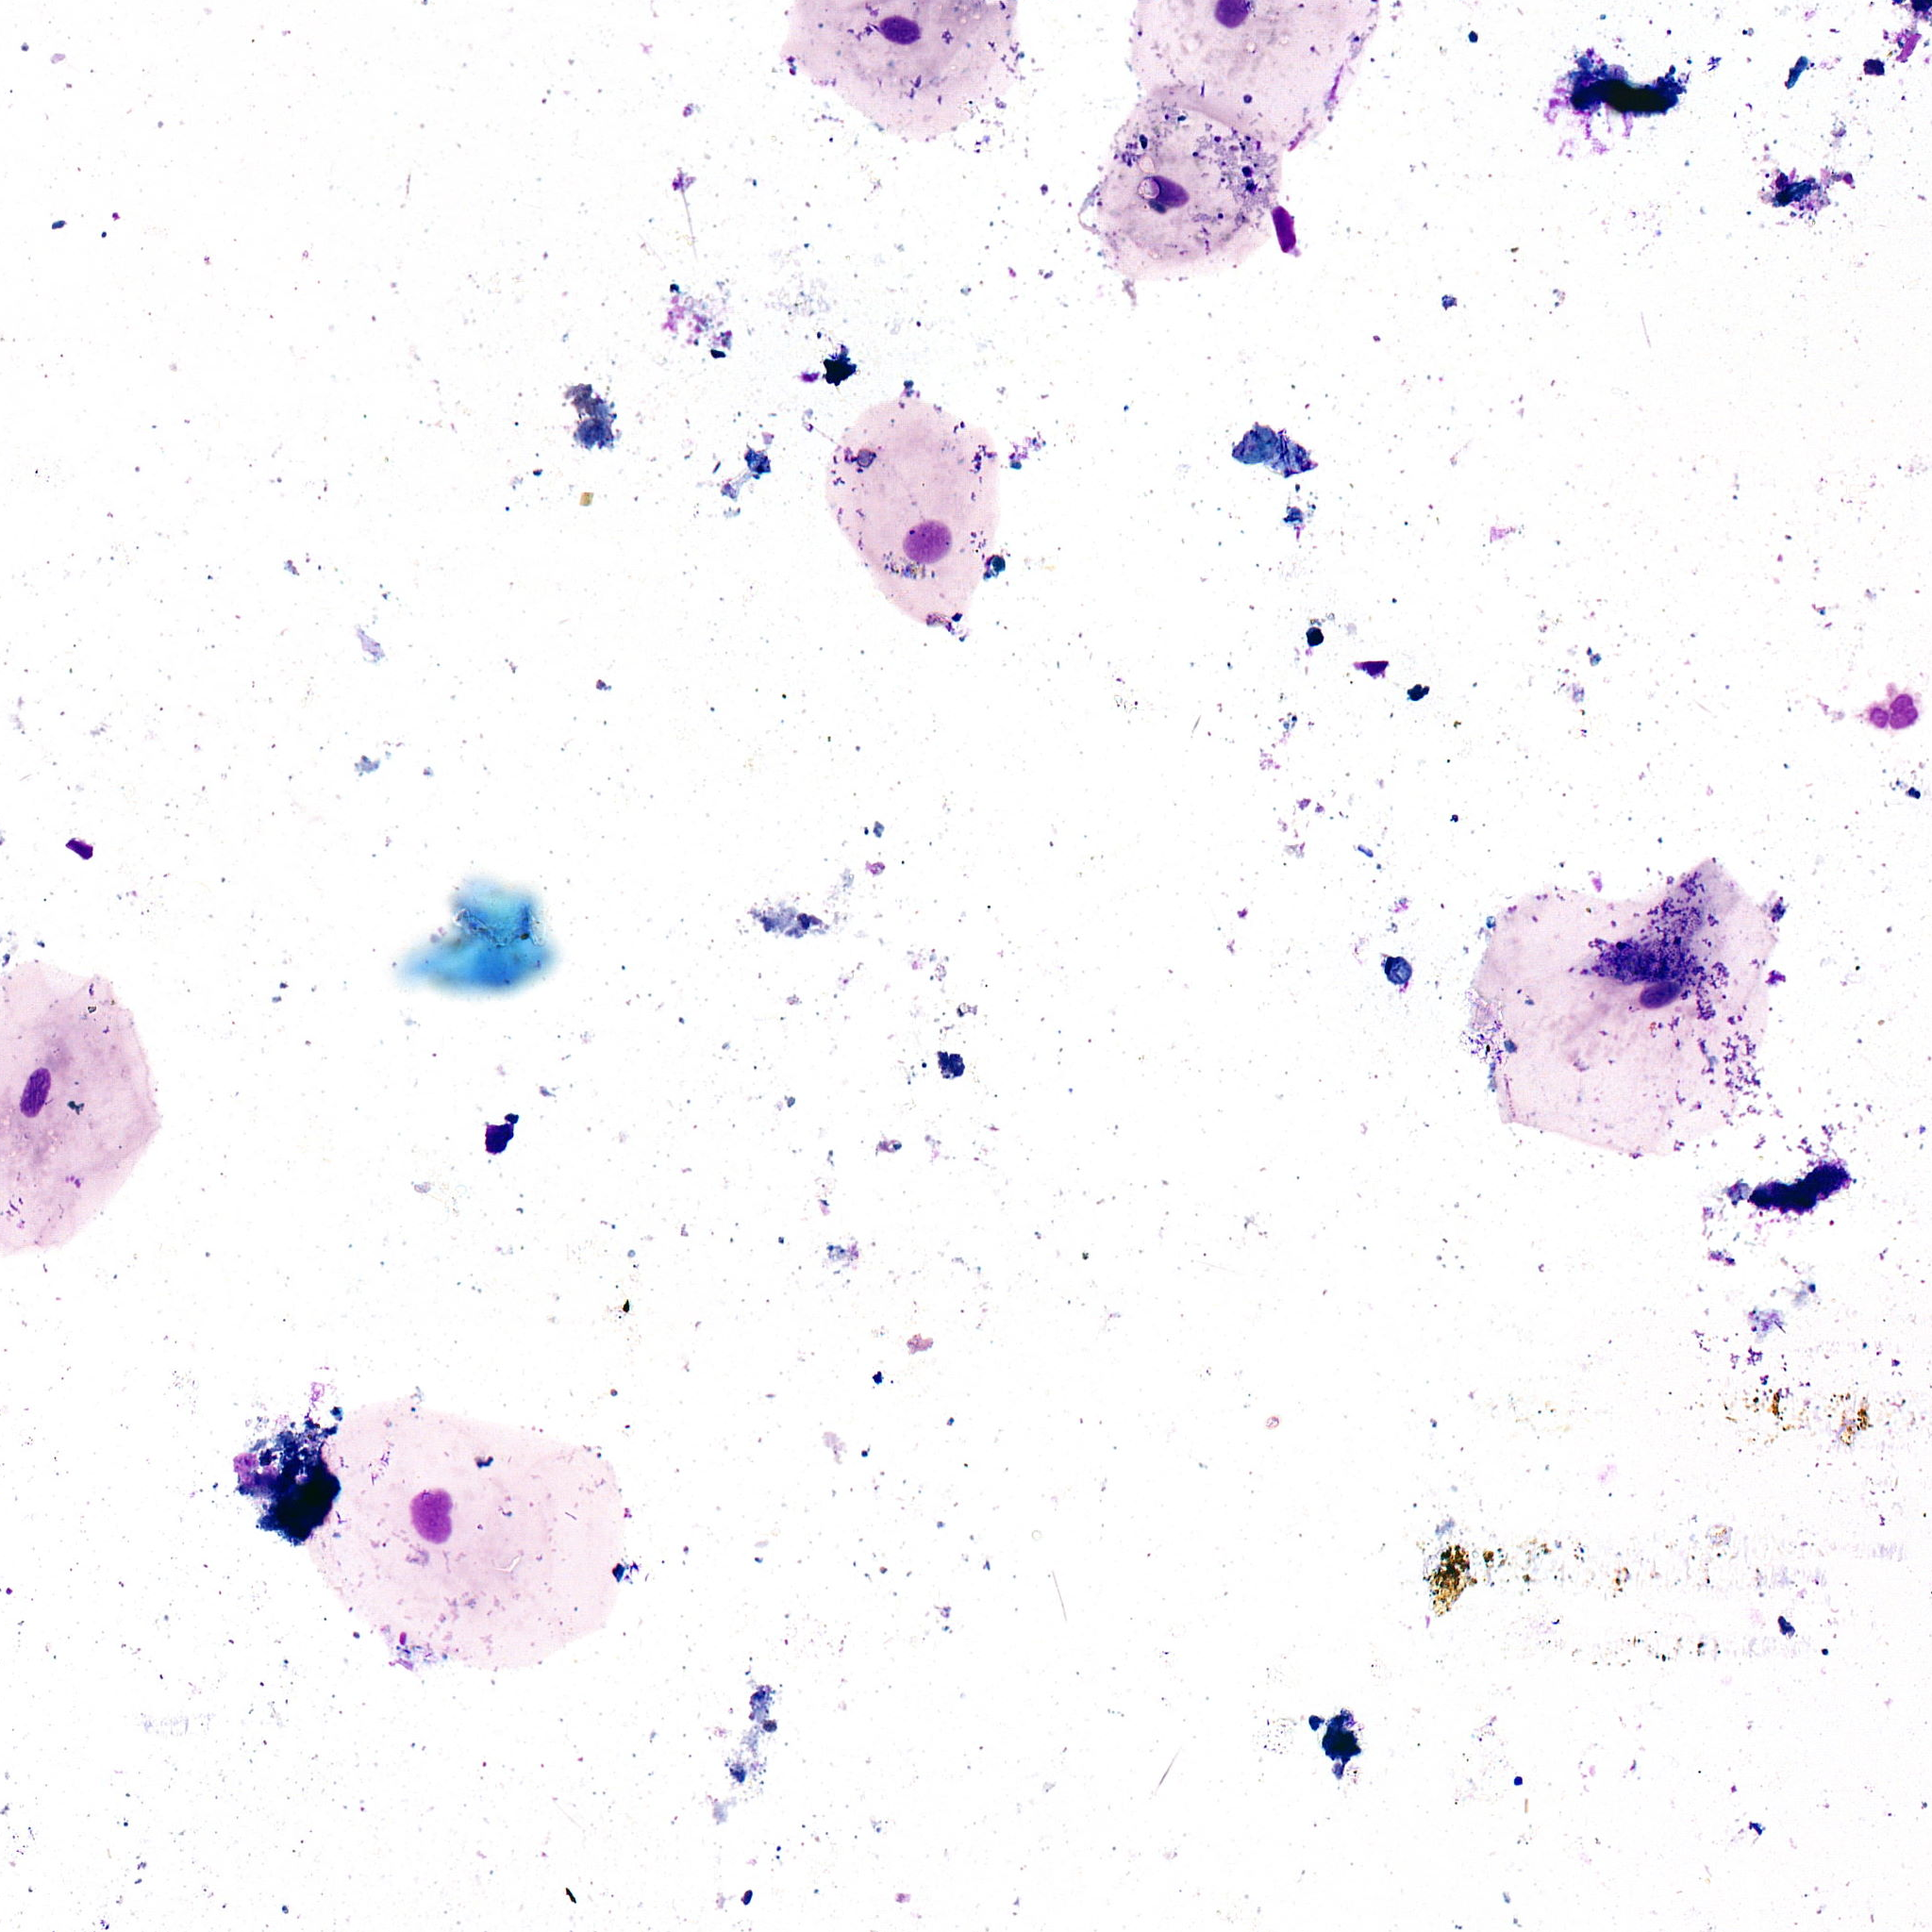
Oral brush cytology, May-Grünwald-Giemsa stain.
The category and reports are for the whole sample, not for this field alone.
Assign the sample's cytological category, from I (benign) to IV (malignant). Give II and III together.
Category I: benign squamous cells without atypia.
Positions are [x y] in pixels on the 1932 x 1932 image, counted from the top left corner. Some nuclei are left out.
Nuclei: [1234 15]; [901 31]; [1171 192]; [927 541]; [1660 996]; [34 1093]; [430 1516]
First report, for the patient: Normal.
Second report, for this slide: NILM.